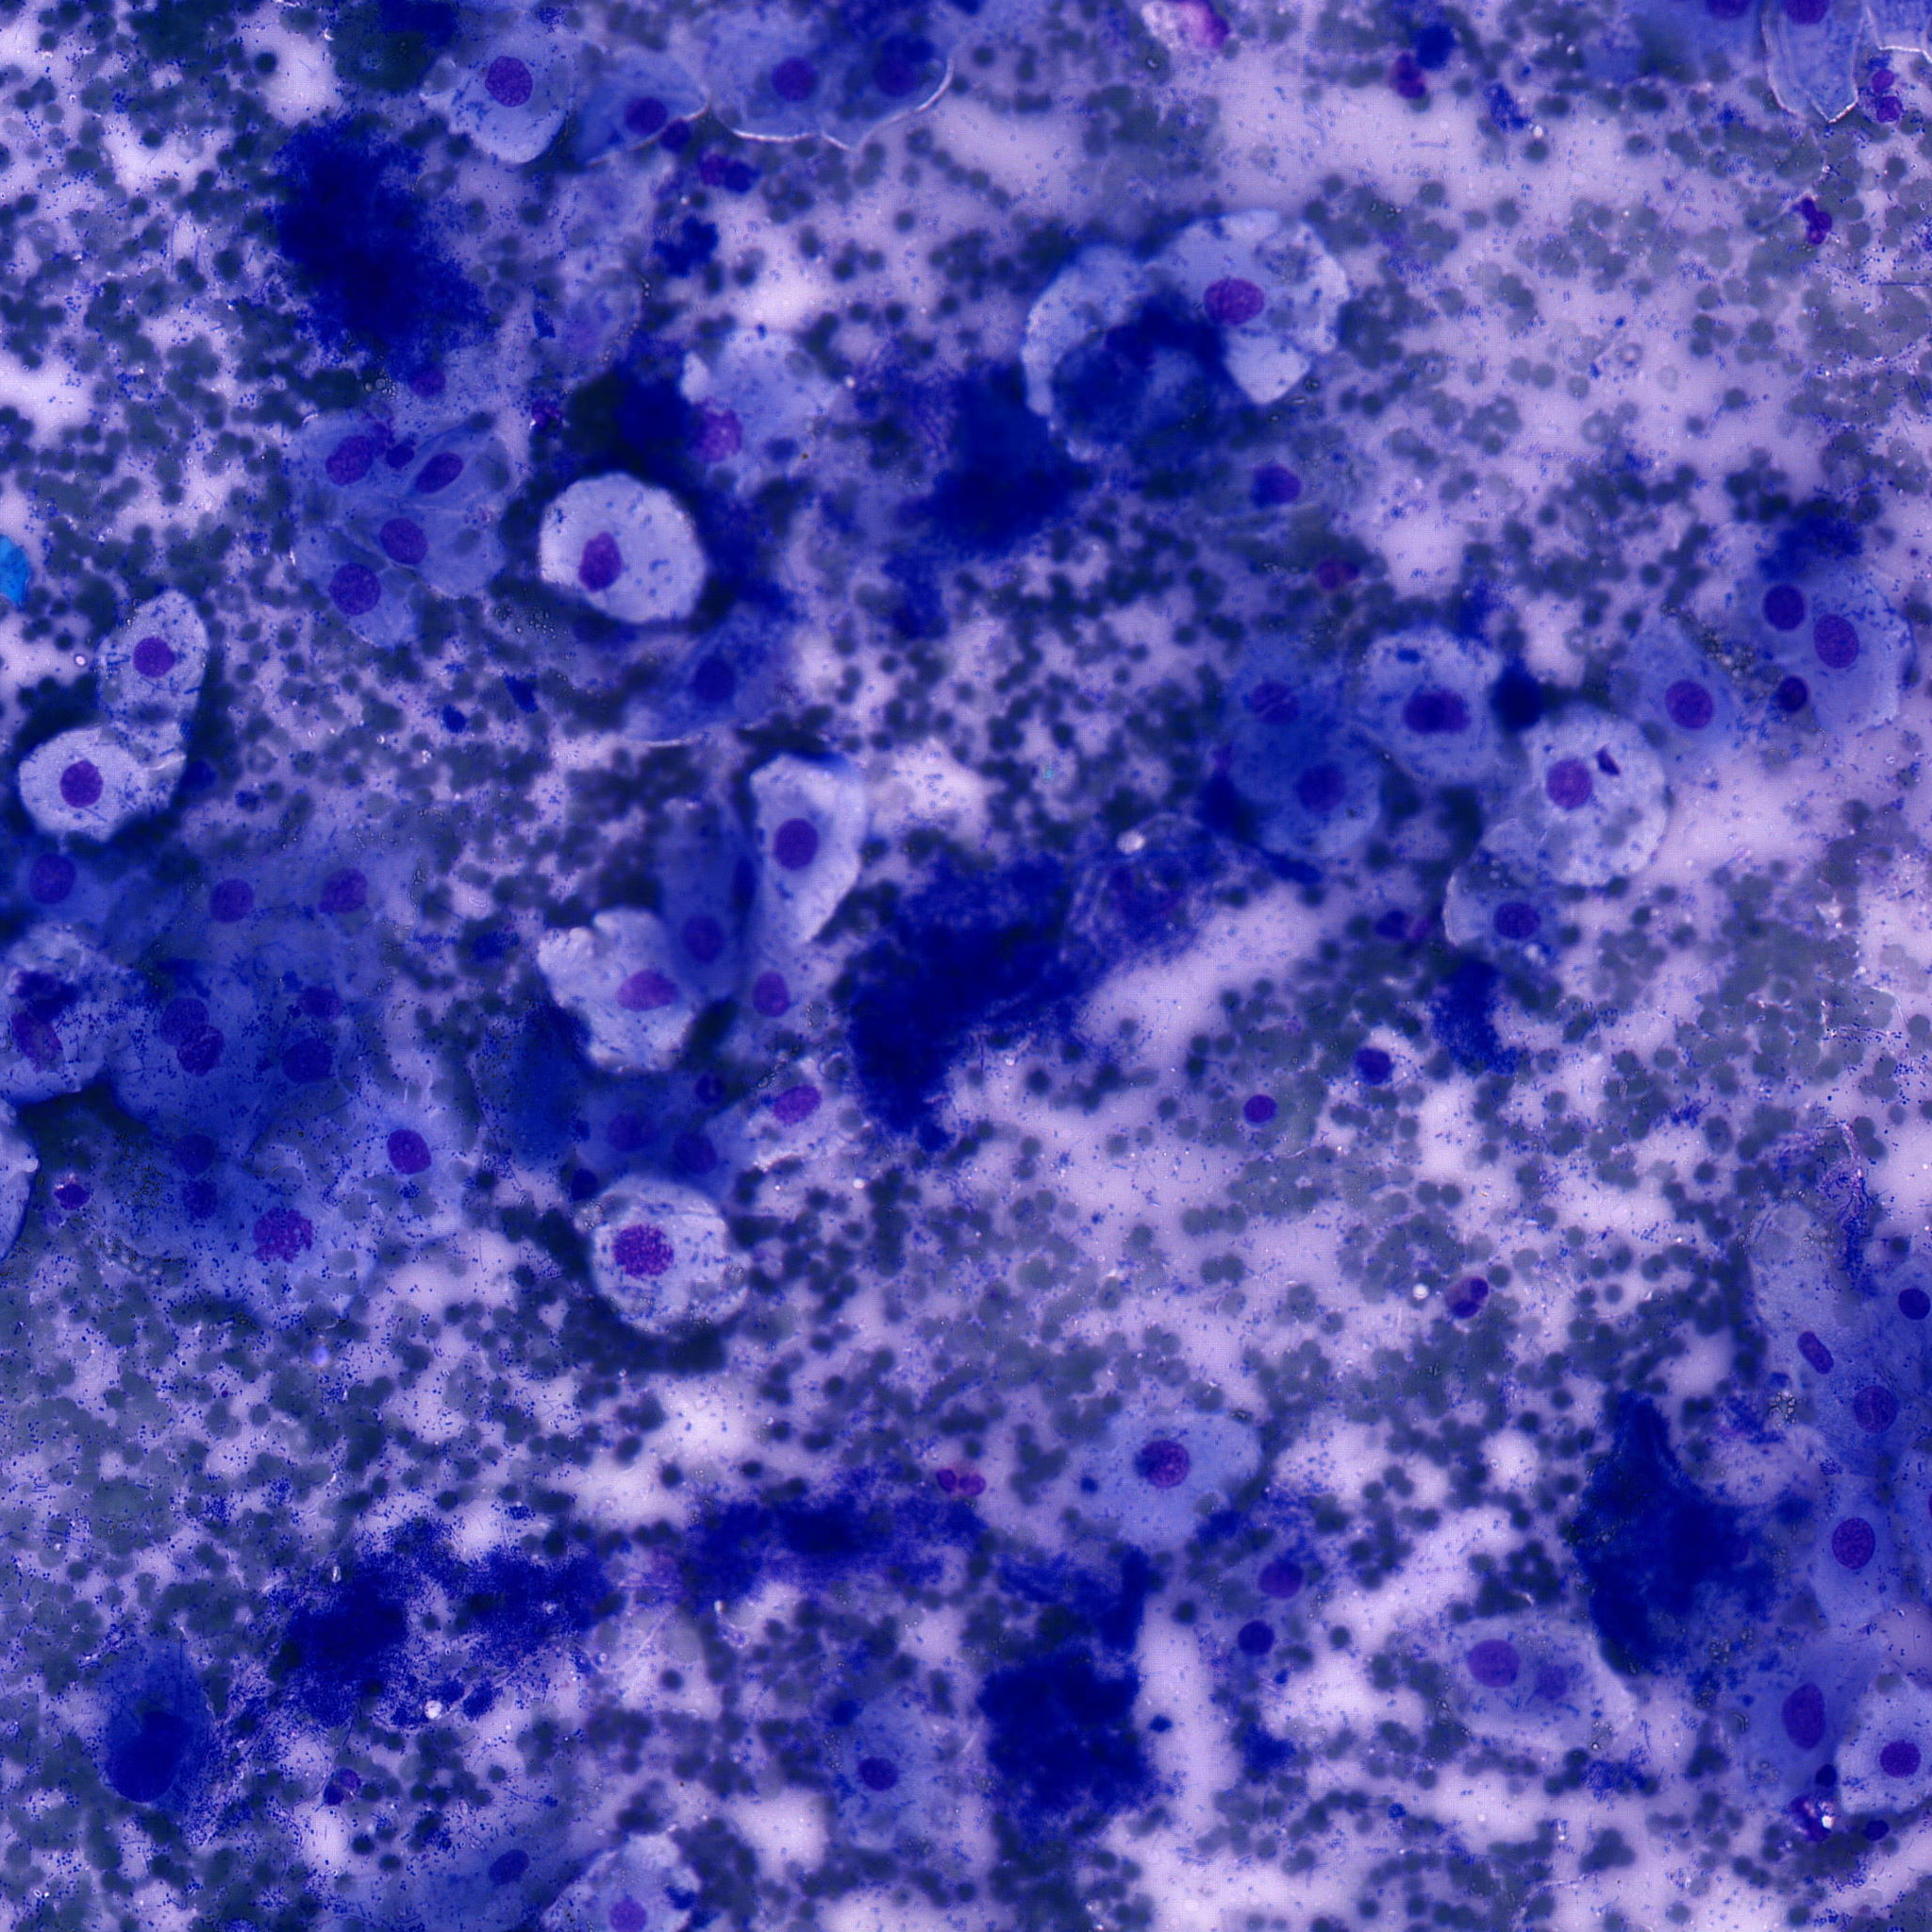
Oral brush cytology, MGG stain.
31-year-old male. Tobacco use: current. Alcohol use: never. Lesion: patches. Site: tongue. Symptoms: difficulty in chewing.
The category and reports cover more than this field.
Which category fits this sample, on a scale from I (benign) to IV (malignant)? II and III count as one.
Category I: normal or benign squamous epithelial cells, no cytological atypia.
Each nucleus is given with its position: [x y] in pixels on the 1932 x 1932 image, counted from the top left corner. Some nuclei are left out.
Nuclei: [895 75]; [793 78]; [508 81]; [646 116]; [1233 300]; [351 457]; [437 472]; [401 541]; [600 561]; [354 590]; [1783 607]; [1835 641]; [153 657]; [712 678]; [1688 704]; [1435 710]; [81 783]; [1569 783]; [1318 787]; [794 844]; [51 879]; [341 890]; [230 900]; [703 938]; [647 989]; [770 994]; [183 1022]; [307 1059]; [797 1104]; [409 1152]; [192 1154]; [642 1250]; [1914 1304]; [1876 1408]; [1161 1463]; [1853 1543]; [1281 1581]; [1498 1663]; [1806 1718]; [1901 1758]; [878 1774]
Patient's initial cytology report: Normal.
Review of this slide: NILM (glandular cells).